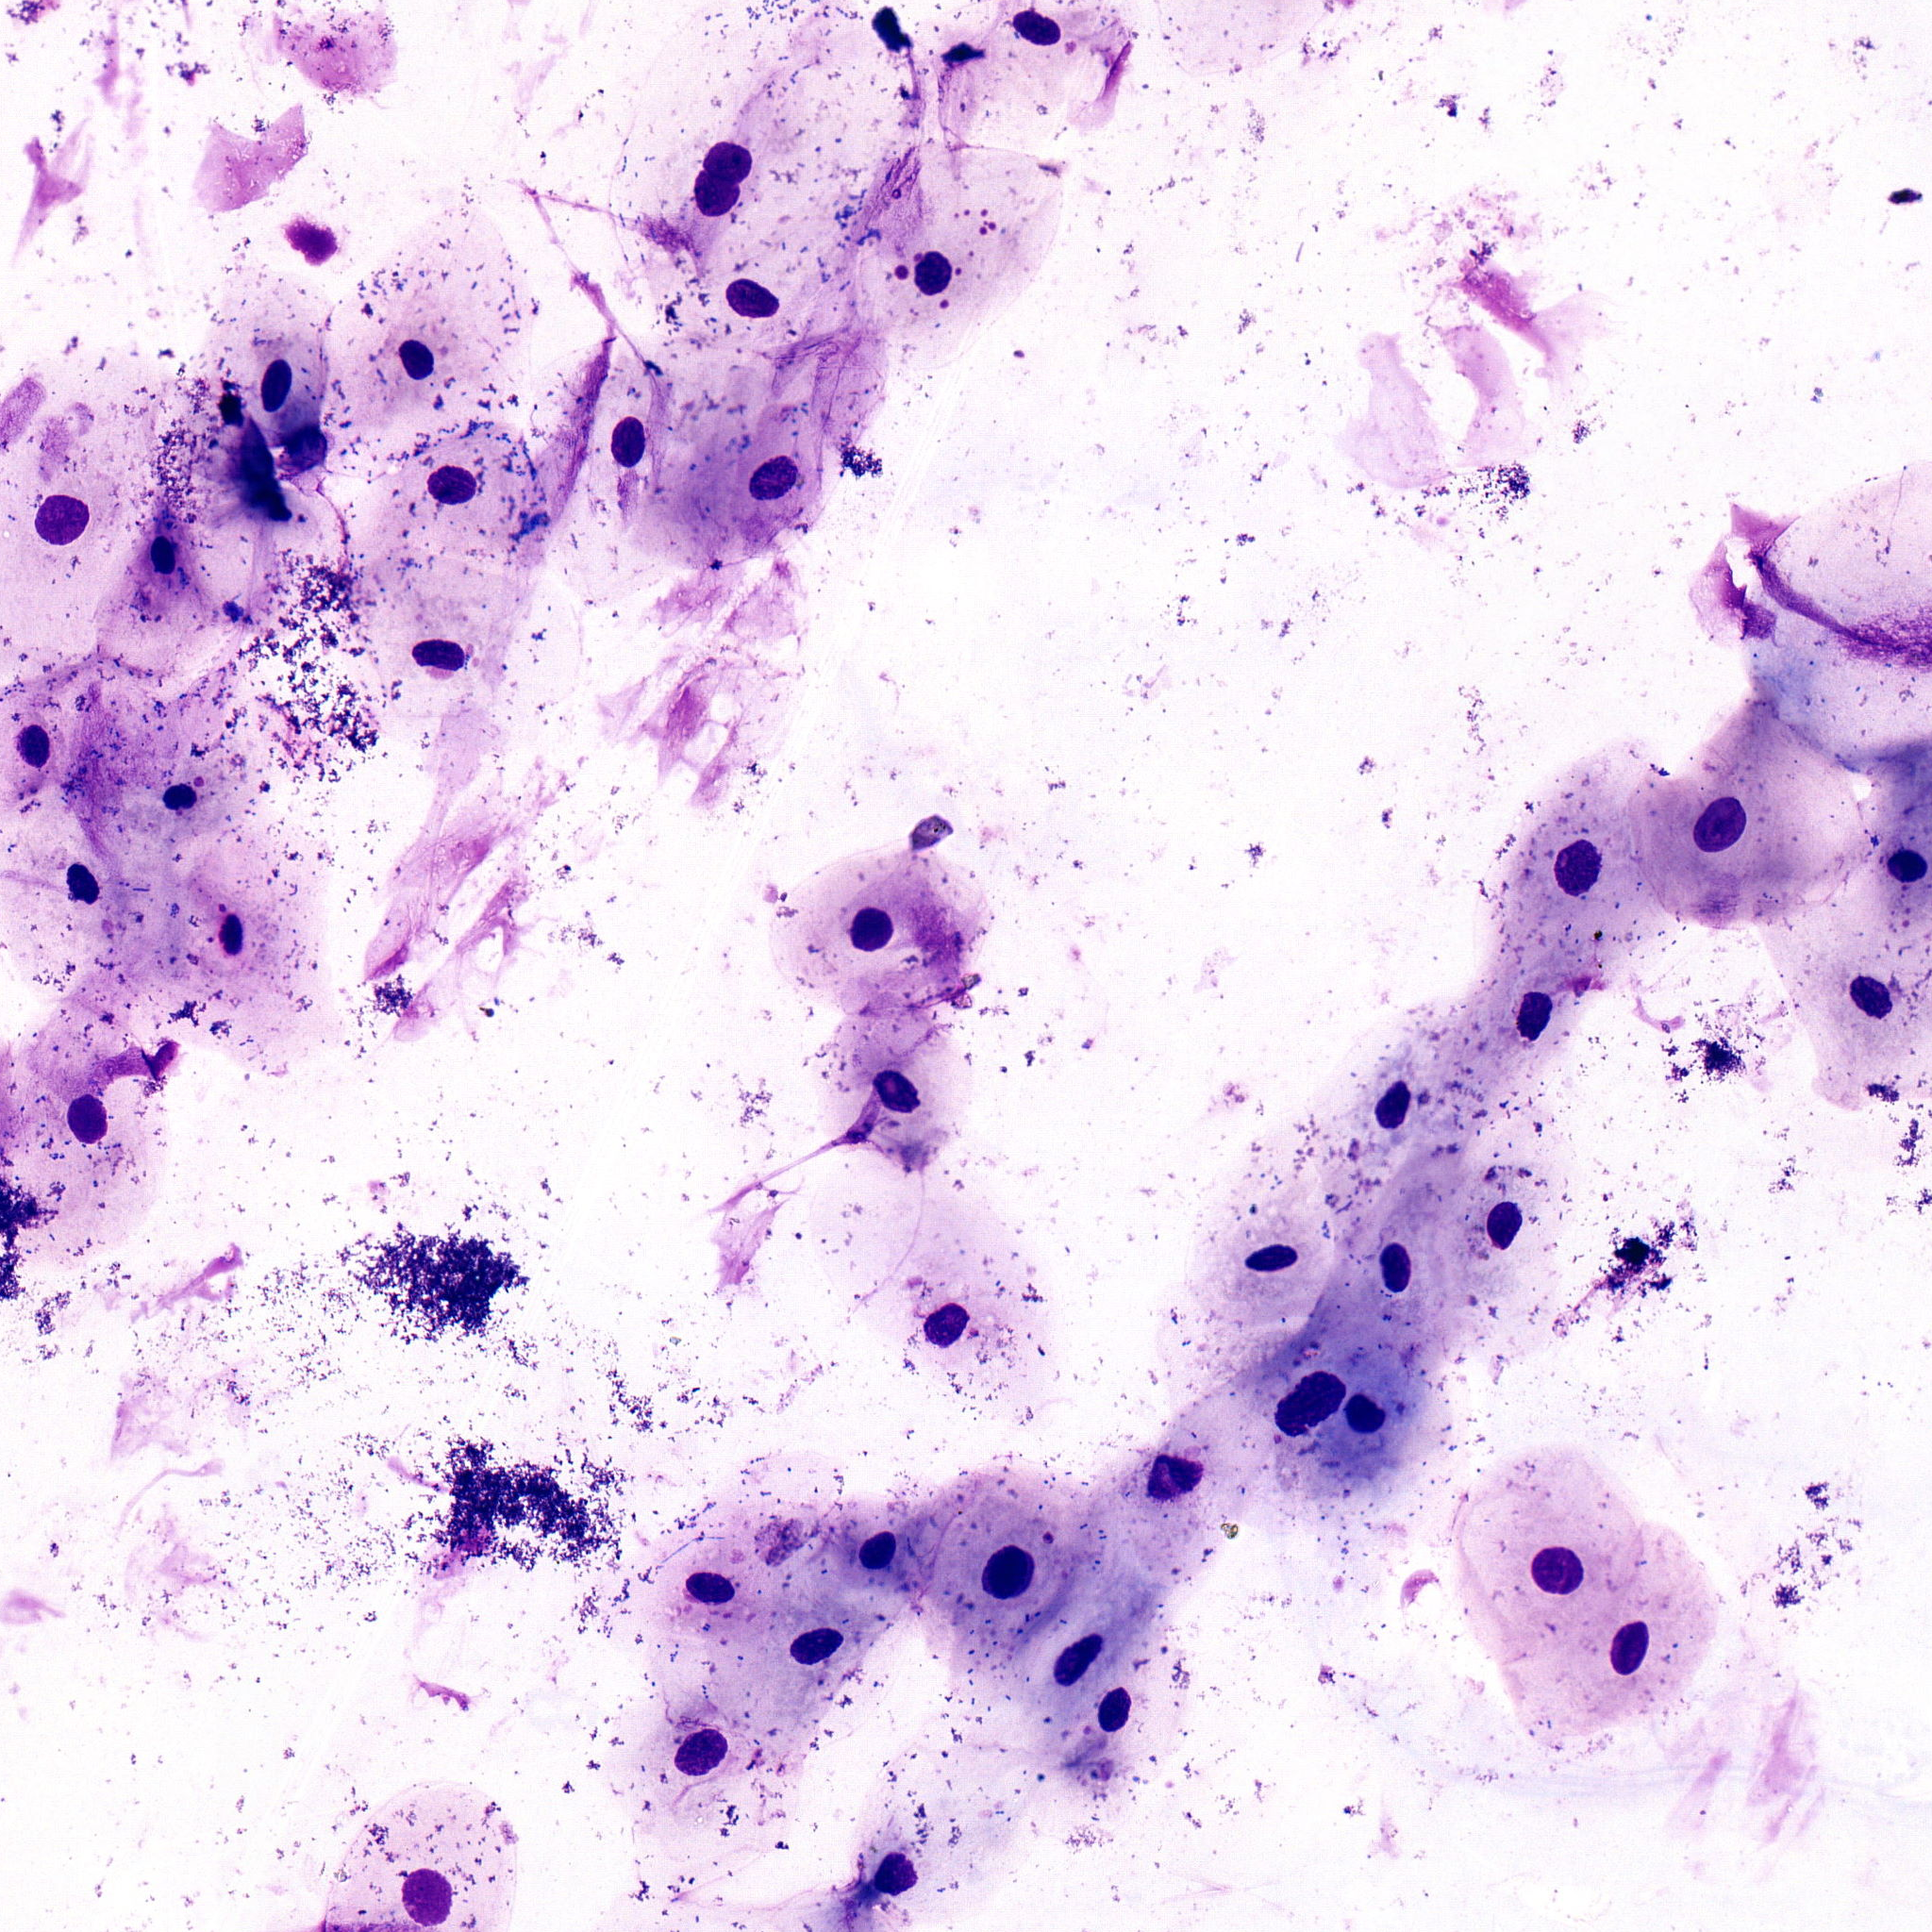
Oral brush cytology, MGG stain.
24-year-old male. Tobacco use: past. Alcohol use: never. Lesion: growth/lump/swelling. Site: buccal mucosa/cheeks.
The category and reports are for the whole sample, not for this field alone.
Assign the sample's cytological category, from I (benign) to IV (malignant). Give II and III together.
Category I: benign squamous cells without atypia.
Original report on the patient: Normal.
Later read of this slide: Normal.
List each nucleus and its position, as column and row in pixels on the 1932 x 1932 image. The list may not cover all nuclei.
Nuclei: column 1038, row 28; column 729, row 163; column 933, row 273; column 752, row 298; column 416, row 359; column 276, row 385; column 628, row 442; column 308, row 448; column 774, row 478; column 452, row 484; column 63, row 520; column 162, row 554; column 438, row 656; column 33, row 746; column 180, row 797; column 1719, row 824; column 1907, row 866; column 1577, row 867; column 83, row 883; column 871, row 929; column 231, row 934; column 1871, row 996; column 1534, row 1016; column 896, row 1091; column 1393, row 1105; column 87, row 1118; column 1504, row 1224; column 1272, row 1259; column 1395, row 1267; column 947, row 1325; column 1364, row 1413; column 1175, row 1477; column 877, row 1550; column 1557, row 1570; column 1008, row 1572; column 710, row 1588; column 816, row 1646; column 1629, row 1648; column 1078, row 1660; column 1114, row 1709; column 701, row 1752; column 896, row 1874; column 427, row 1898